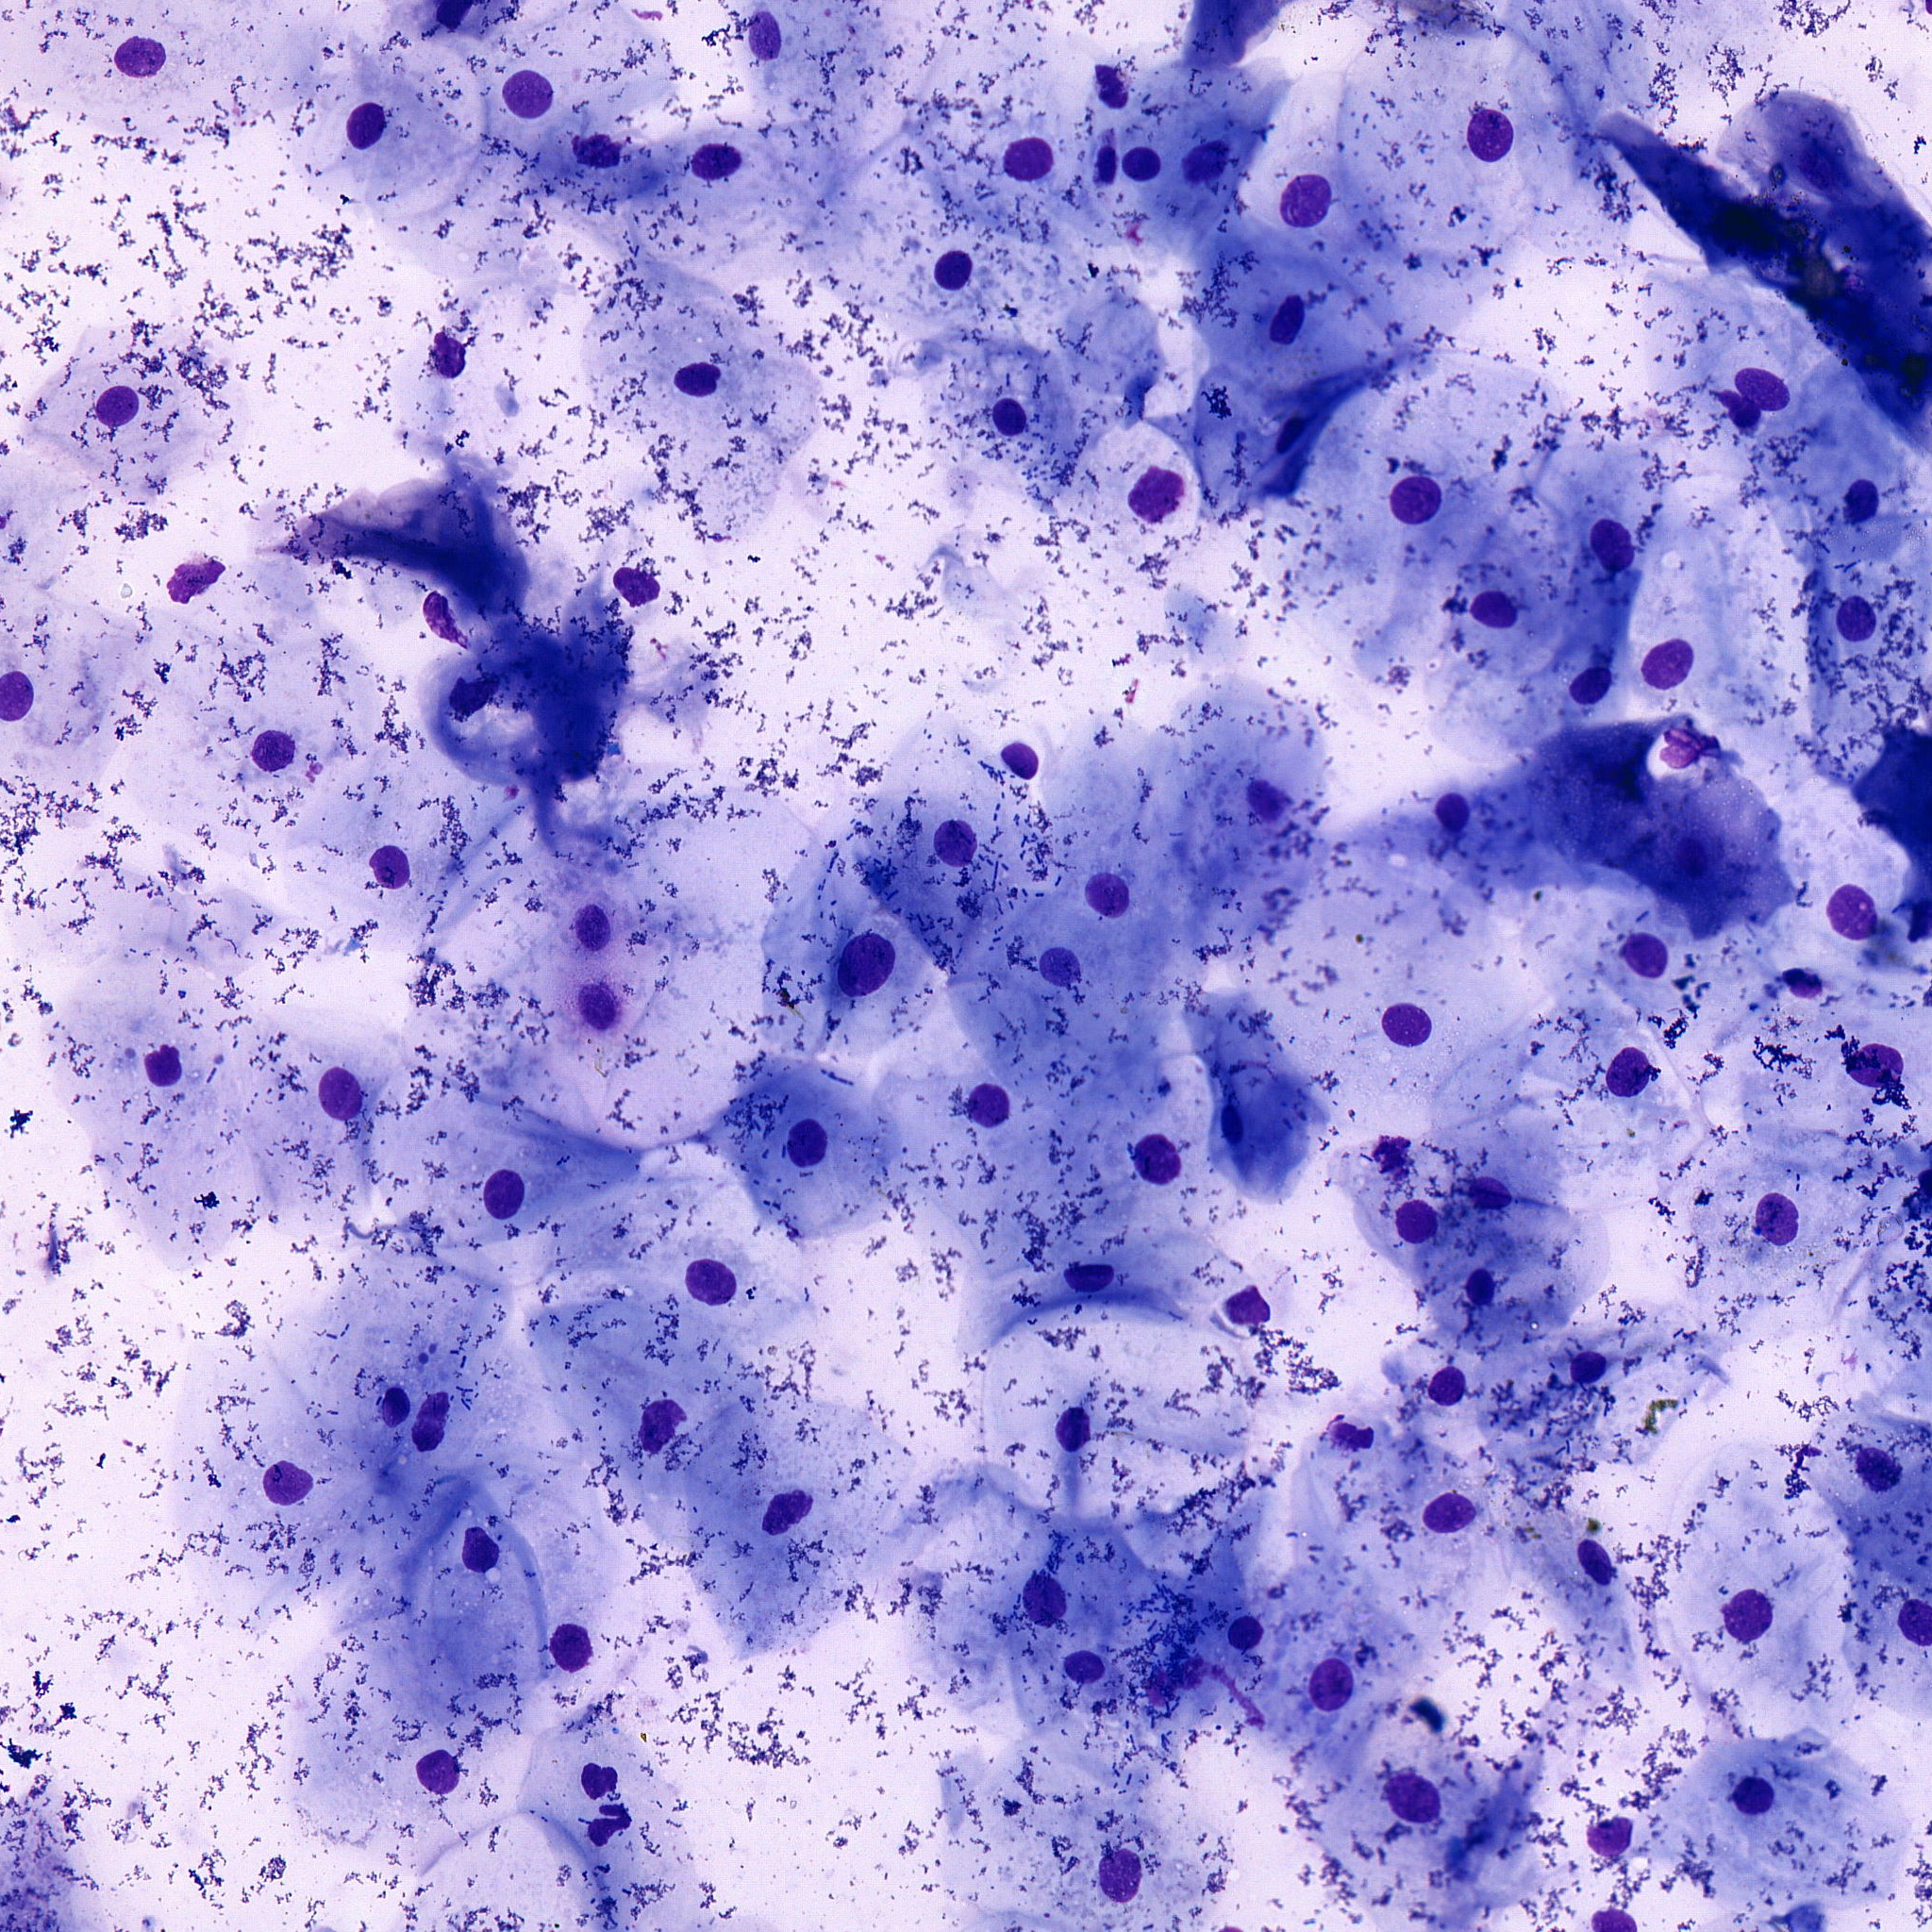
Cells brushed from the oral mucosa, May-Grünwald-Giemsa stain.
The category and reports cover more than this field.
Sample category I (scale I to IV): normal or benign squamous epithelial cells, no cytological atypia.
Patient's initial cytology report: Normal.
Review of this slide: Normal.
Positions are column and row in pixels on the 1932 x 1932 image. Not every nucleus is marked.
Nuclei: column 454, row 15; column 766, row 38; column 140, row 58; column 365, row 126; column 1491, row 135; column 597, row 151; column 1029, row 160; column 1205, row 162; column 716, row 163; column 1306, row 201; column 1753, row 229; column 952, row 270; column 1287, row 319; column 1914, row 374; column 697, row 379; column 117, row 406; column 1010, row 416; column 1156, row 494; column 1416, row 501; column 1861, row 502; column 1612, row 546; column 1493, row 609; column 1857, row 618; column 1668, row 664; column 1590, row 686; column 17, row 697; column 273, row 752; column 1268, row 802; column 1453, row 813; column 956, row 844; column 390, row 867; column 1108, row 895; column 1853, row 913; column 591, row 928; column 1646, row 956; column 866, row 965; column 1062, row 967; column 595, row 1007; column 1407, row 1025; column 163, row 1065; column 1875, row 1065; column 1629, row 1070; column 341, row 1092; column 988, row 1106; column 807, row 1142; column 1156, row 1158; column 1490, row 1193; column 504, row 1194; column 1777, row 1218; column 1416, row 1221; column 1088, row 1278; column 711, row 1282; column 1481, row 1287; column 1589, row 1367; column 1448, row 1386; column 396, row 1407; column 431, row 1422; column 663, row 1427; column 1073, row 1430; column 1353, row 1437; column 1879, row 1471; column 289, row 1482; column 786, row 1513; column 1449, row 1513; column 481, row 1549; column 1594, row 1562; column 1044, row 1601; column 1747, row 1616; column 1915, row 1622; column 1246, row 1632; column 572, row 1649; column 1085, row 1667; column 1332, row 1685; column 438, row 1771; column 599, row 1781; column 1752, row 1795; column 1411, row 1799; column 1610, row 1838; column 1121, row 1875; column 1614, row 1919